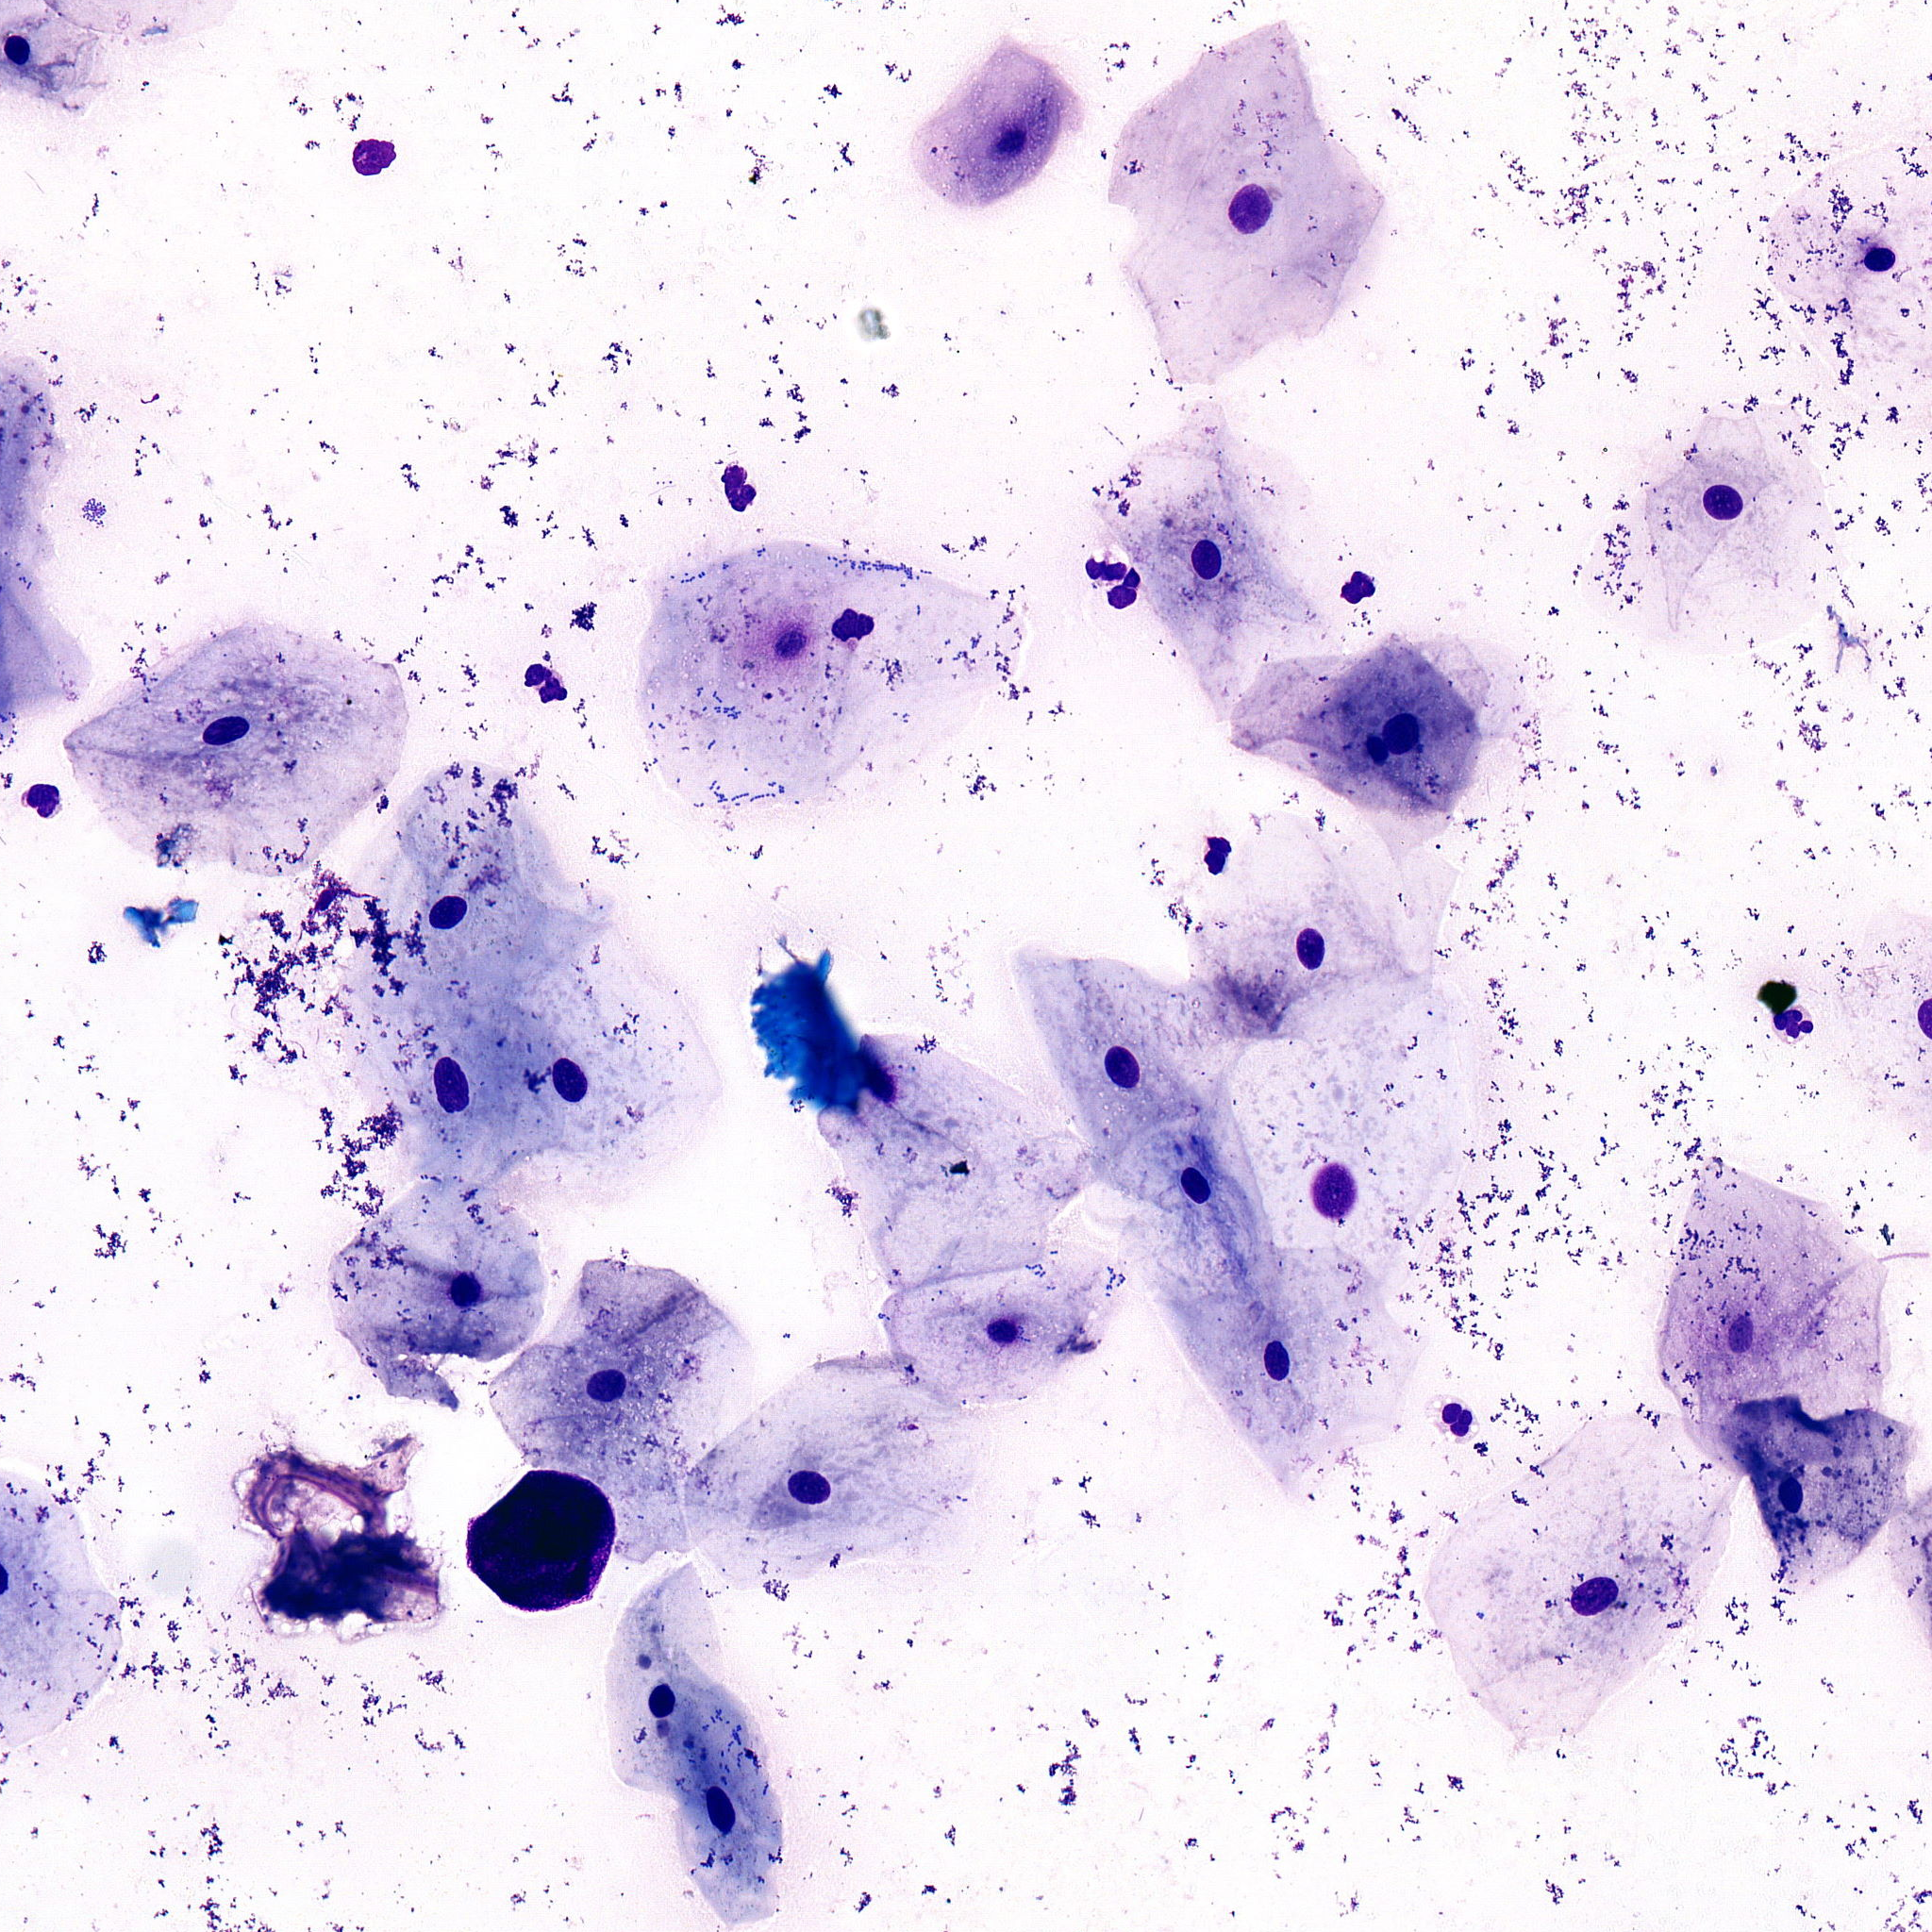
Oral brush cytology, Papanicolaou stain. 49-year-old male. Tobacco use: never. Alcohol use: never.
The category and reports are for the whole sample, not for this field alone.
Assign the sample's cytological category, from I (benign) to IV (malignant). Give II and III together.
Category I: normal or benign squamous epithelial cells, no cytological atypia.
First report, for the patient: Normal.
Second report, for this slide: NILM.
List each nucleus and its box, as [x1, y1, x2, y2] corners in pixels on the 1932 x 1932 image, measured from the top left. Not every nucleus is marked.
Nuclei: [5, 35, 29, 65]; [997, 129, 1026, 154]; [1228, 183, 1273, 234]; [1865, 248, 1895, 271]; [1703, 485, 1742, 521]; [1191, 540, 1222, 579]; [774, 631, 808, 659]; [203, 716, 249, 745]; [1382, 714, 1420, 754]; [1366, 734, 1388, 765]; [429, 895, 467, 929]; [1297, 927, 1325, 971]; [1104, 1046, 1141, 1088]; [552, 1057, 588, 1103]; [434, 1057, 468, 1112]; [1180, 1167, 1210, 1203]; [1313, 1162, 1357, 1220]; [450, 1272, 481, 1308]; [986, 1318, 1018, 1343]; [1728, 1314, 1753, 1354]; [1264, 1340, 1290, 1381]; [587, 1370, 625, 1402]; [789, 1471, 831, 1505]; [1779, 1476, 1803, 1513]; [1572, 1577, 1618, 1616]; [649, 1683, 676, 1718]; [707, 1786, 735, 1833]